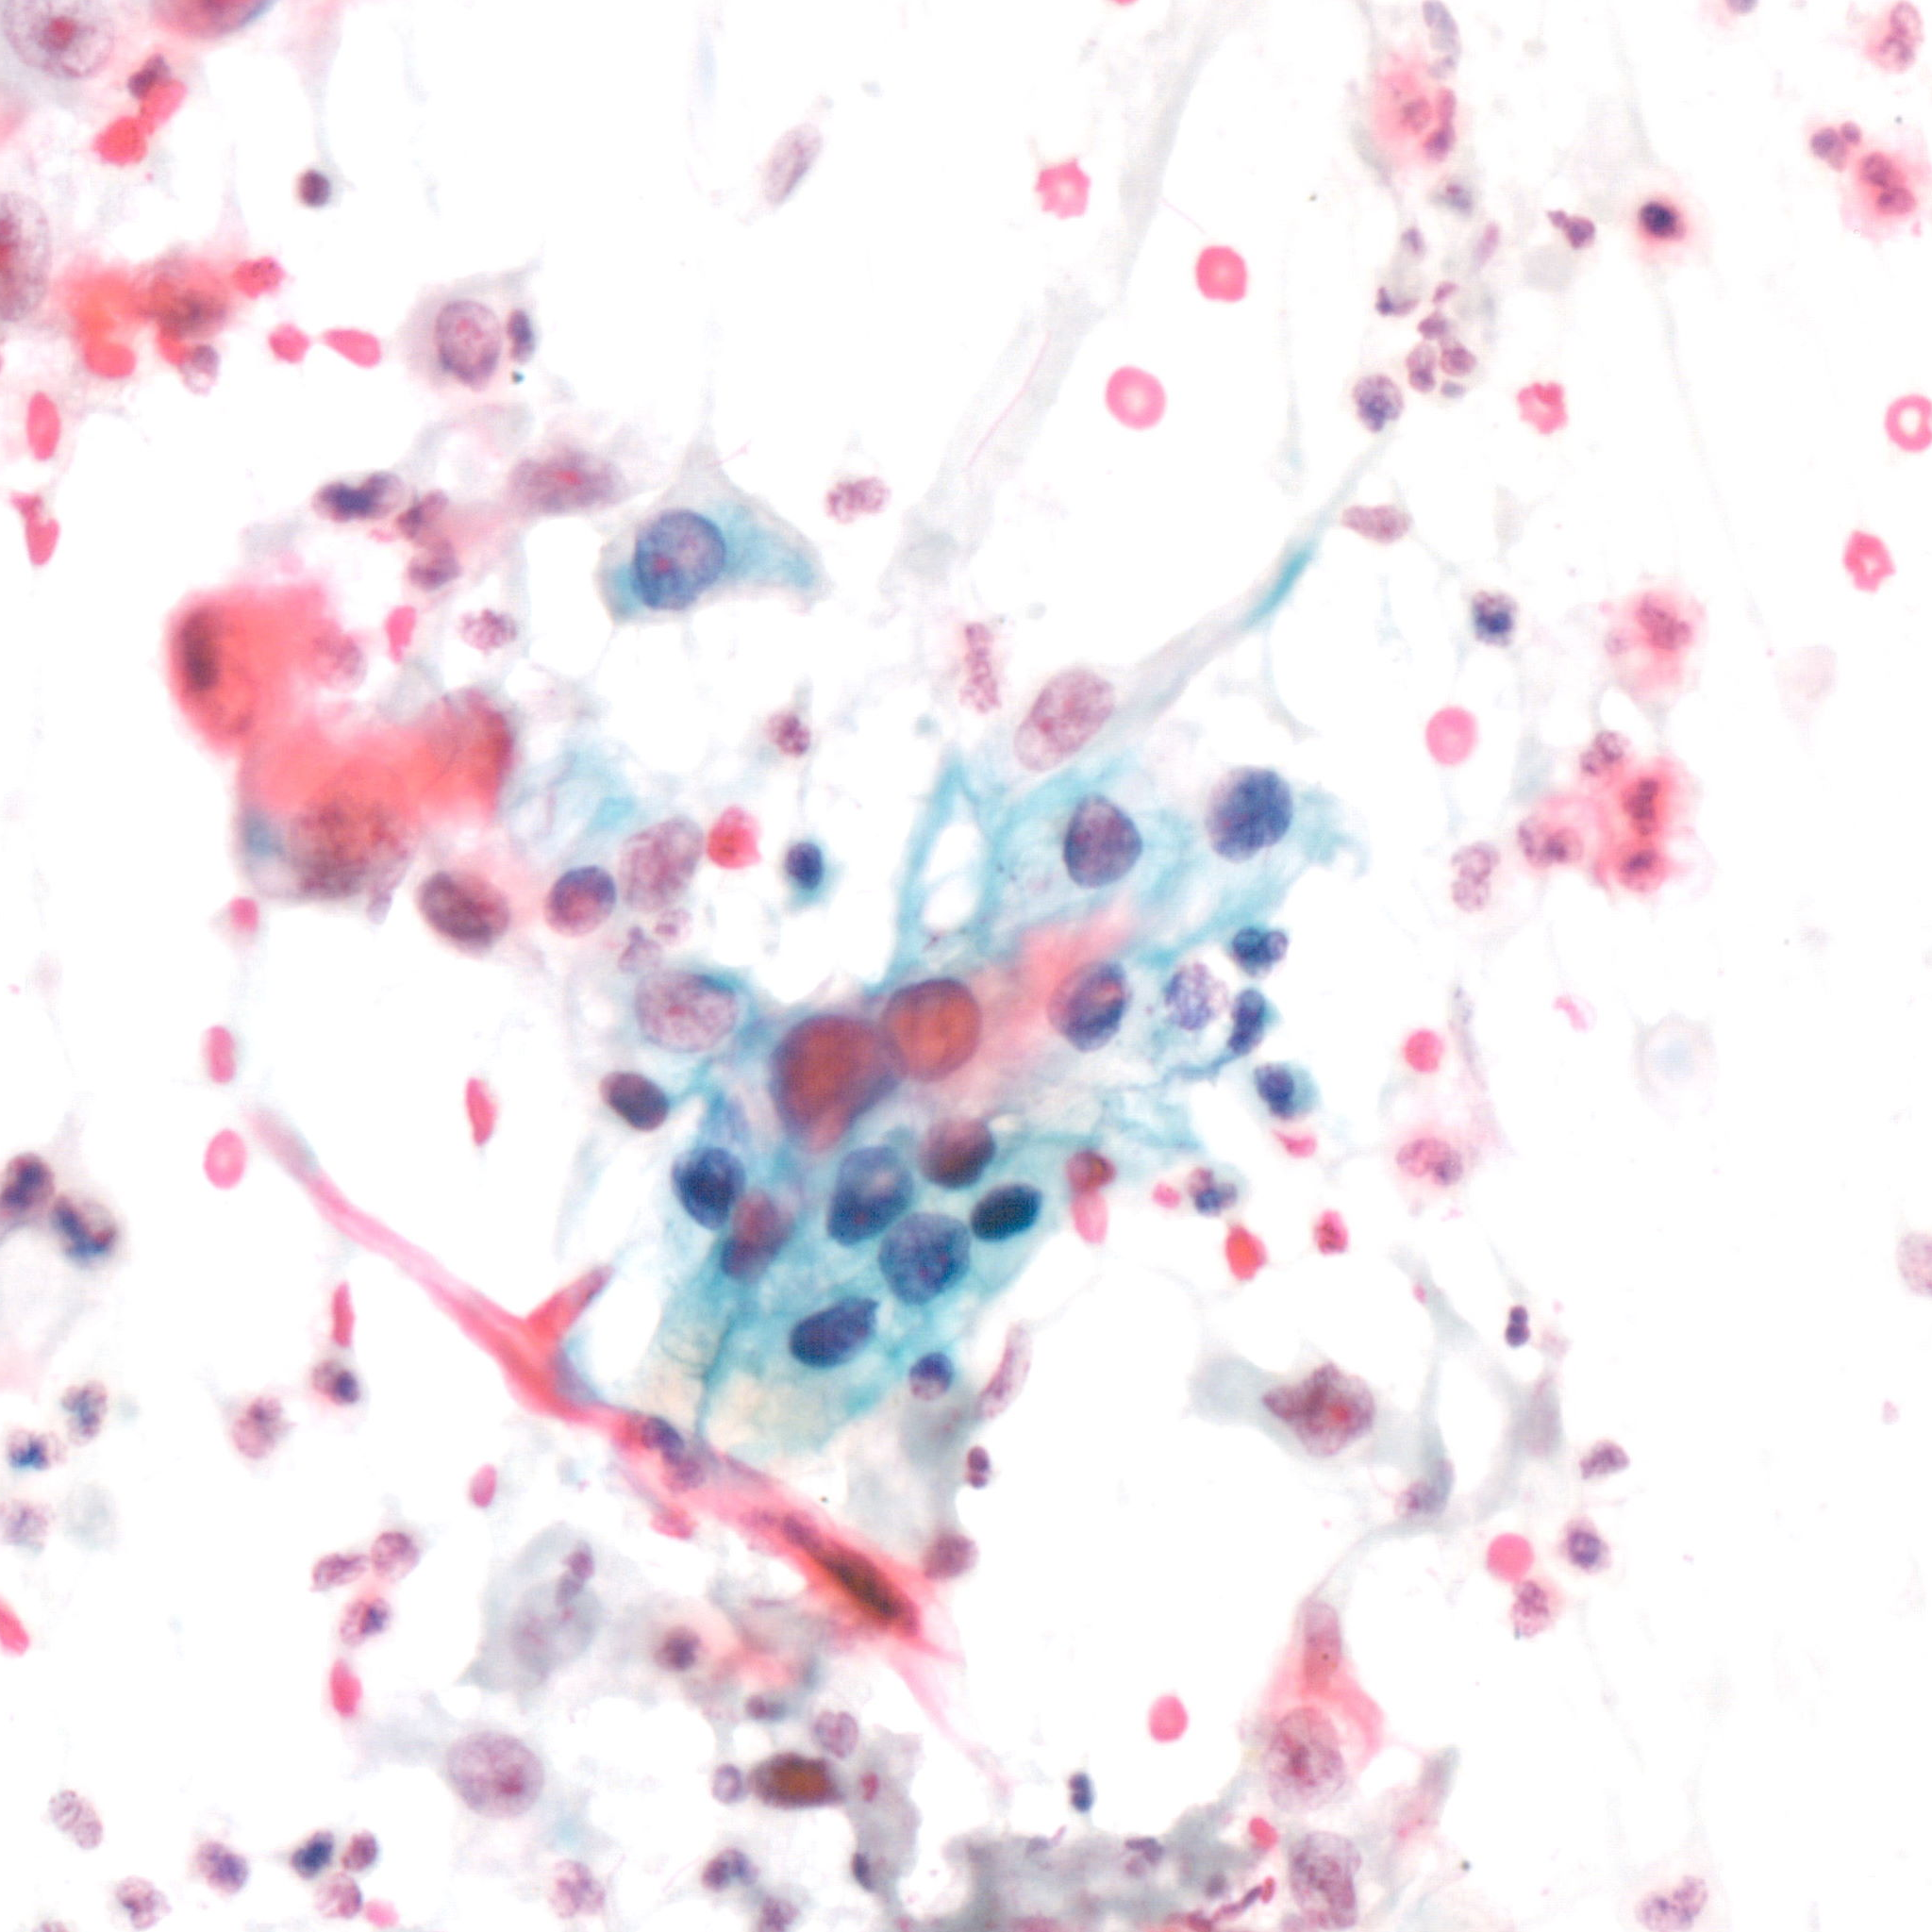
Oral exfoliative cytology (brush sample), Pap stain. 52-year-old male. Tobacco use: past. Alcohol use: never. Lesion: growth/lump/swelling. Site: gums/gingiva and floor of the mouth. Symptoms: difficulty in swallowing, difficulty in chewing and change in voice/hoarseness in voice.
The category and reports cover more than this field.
Sample category IV (scale I to IV): malignant cells with marked atypia.
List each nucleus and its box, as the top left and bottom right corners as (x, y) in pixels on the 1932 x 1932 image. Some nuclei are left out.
Nuclei: (5, 0), (111, 71); (0, 192), (52, 323); (438, 302), (500, 383); (636, 510), (727, 613); (1014, 670), (1110, 770); (1201, 764), (1296, 866); (1065, 796), (1141, 888); (619, 822), (705, 912); (541, 869), (614, 938); (1046, 970), (1125, 1047); (634, 969), (743, 1054); (888, 979), (978, 1082); (774, 1020), (896, 1148); (920, 1119), (989, 1188); (674, 1150), (742, 1224); (830, 1149), (911, 1241); (721, 1203), (789, 1282); (881, 1213), (973, 1303); (791, 1301), (878, 1366); (907, 1355), (954, 1401); (1259, 1708), (1345, 1813); (451, 1734), (541, 1820); (1285, 1835), (1352, 1924)
Original report on the patient: Squamous cell carcinoma.
Later read of this slide: Cell scant, binucleation, crumpled chromatin visible; SCC.